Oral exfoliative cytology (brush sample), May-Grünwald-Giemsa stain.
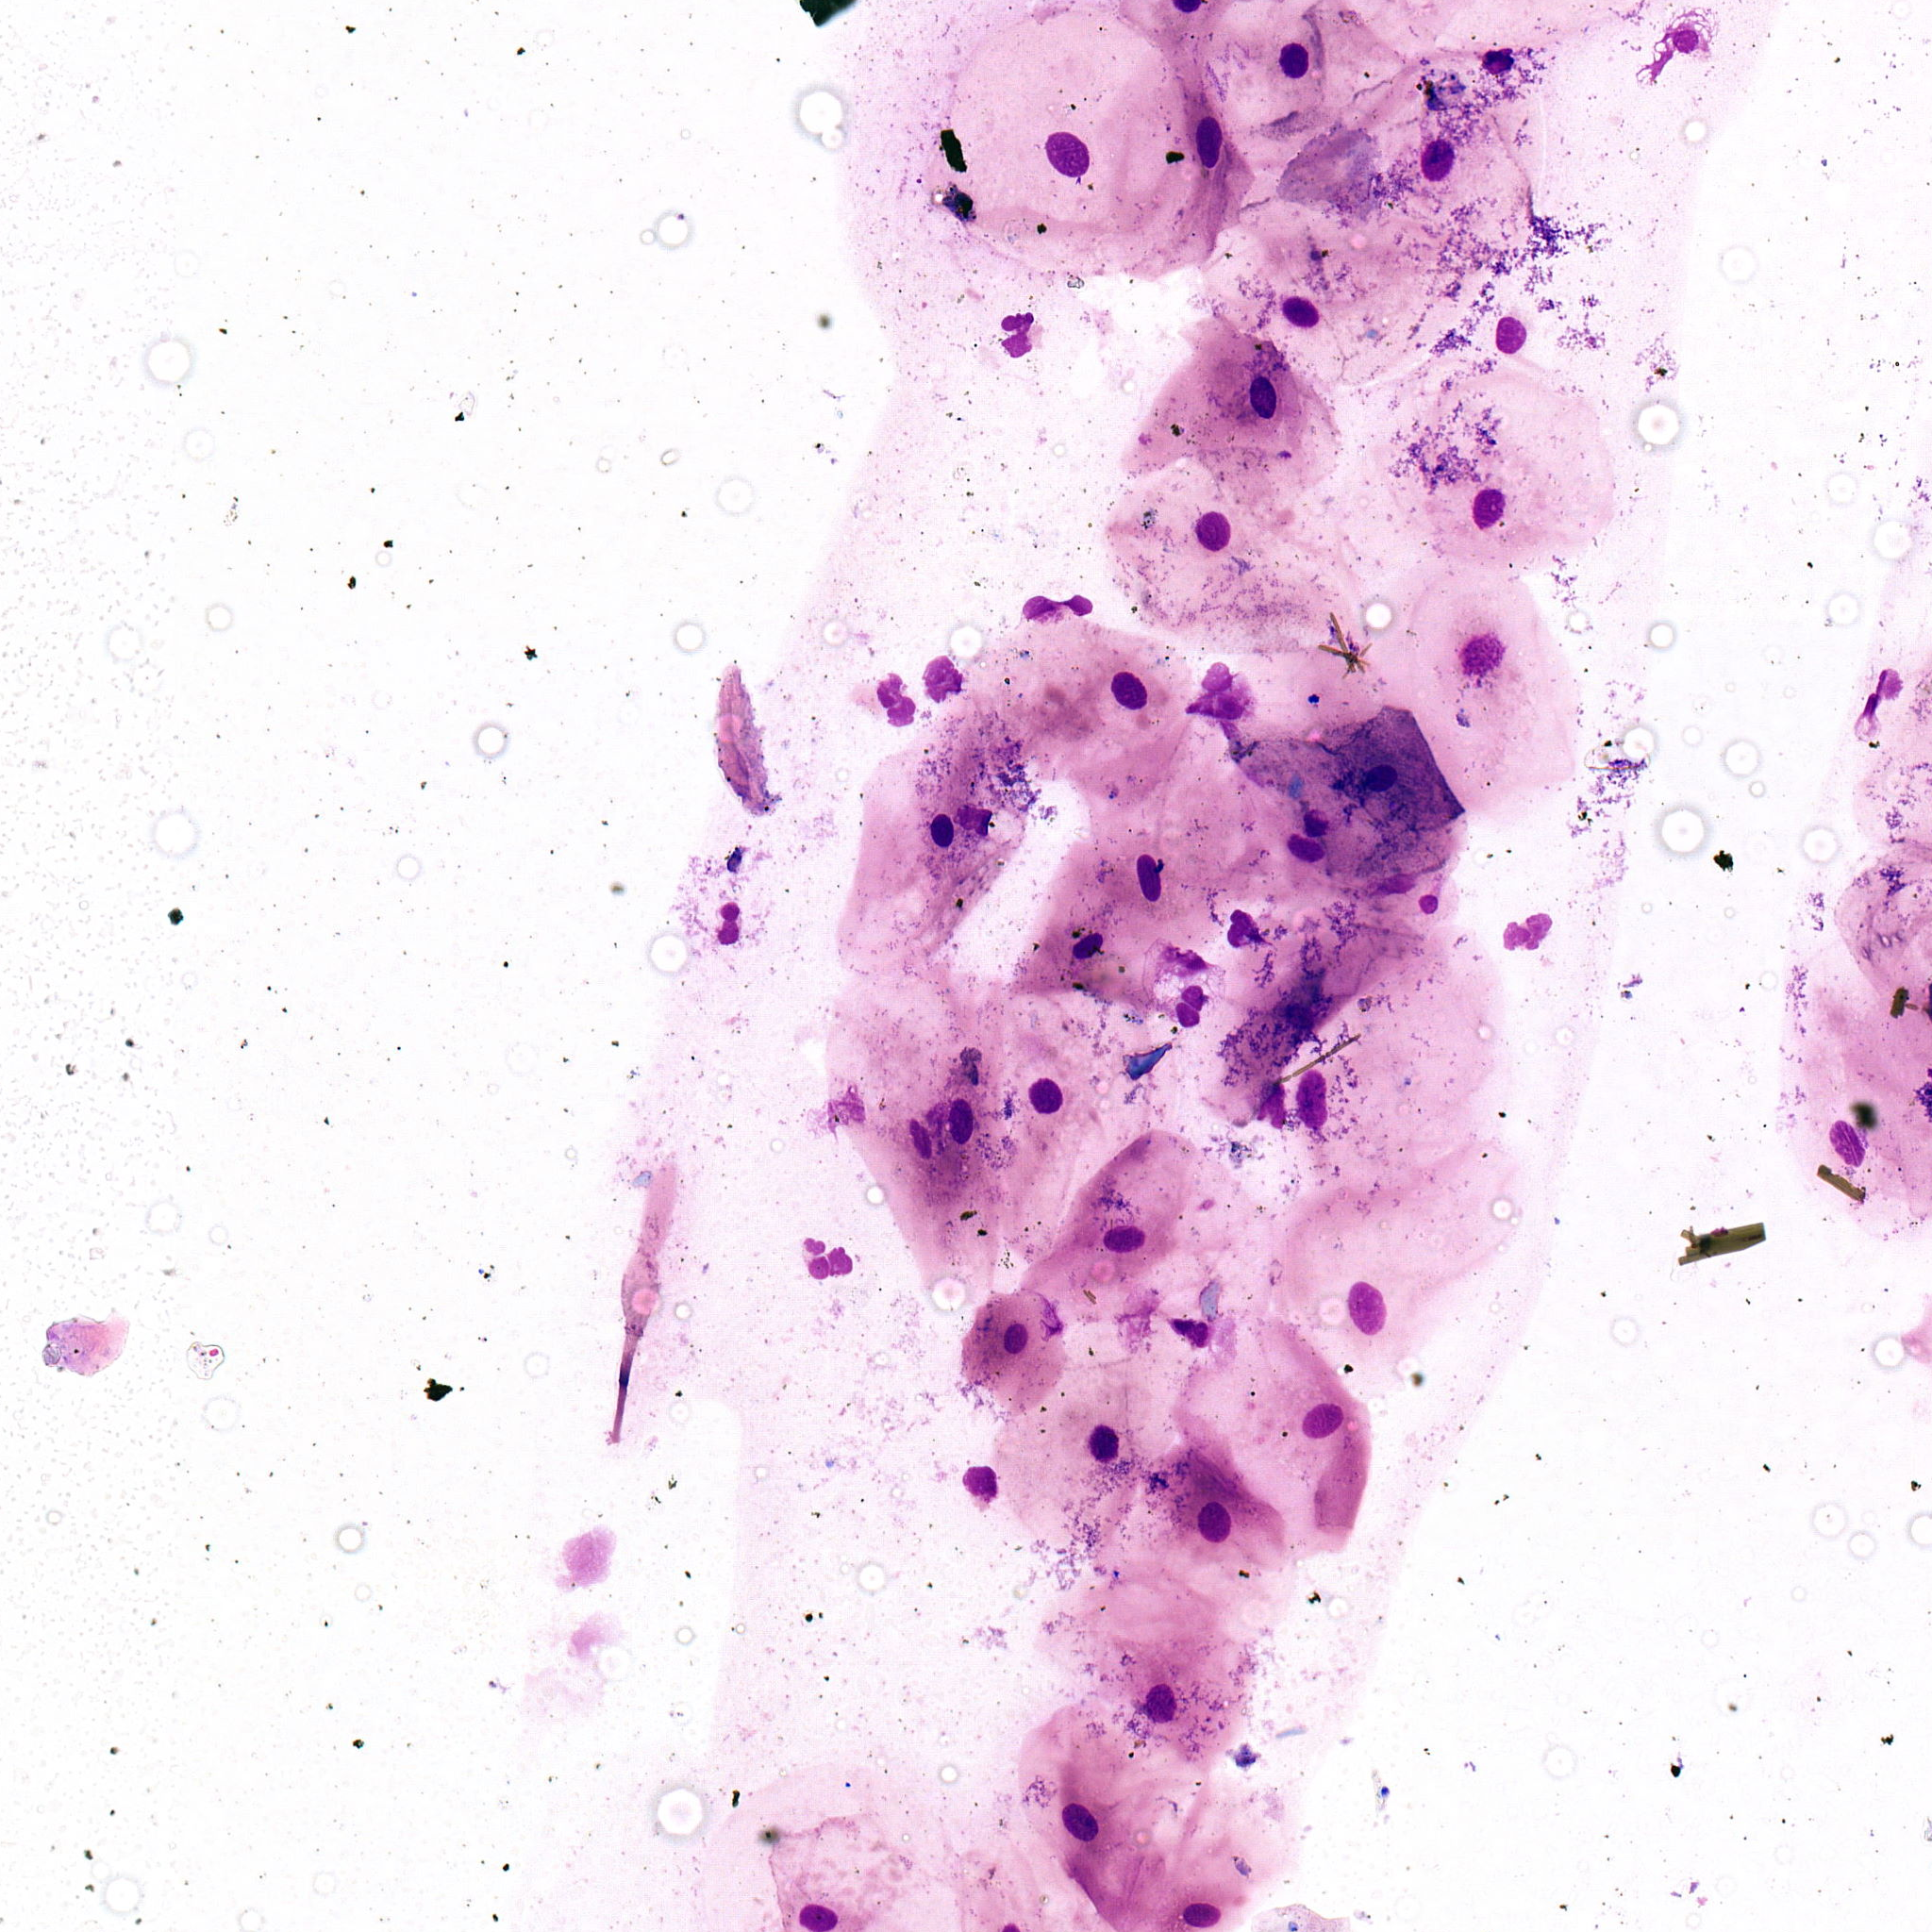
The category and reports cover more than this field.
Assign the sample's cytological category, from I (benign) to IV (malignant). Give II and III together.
Category I: benign squamous cells without atypia.
Patient's initial cytology report: Normal.
Review of this slide: NILM.
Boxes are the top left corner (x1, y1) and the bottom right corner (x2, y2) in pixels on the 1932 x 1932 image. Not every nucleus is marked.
Nuclei: x1=1278, y1=42, x2=1308, y2=77; x1=1044, y1=131, x2=1089, y2=177; x1=1421, y1=139, x2=1454, y2=180; x1=1281, y1=295, x2=1319, y2=327; x1=1249, y1=376, x2=1275, y2=418; x1=1473, y1=489, x2=1505, y2=529; x1=1193, y1=511, x2=1230, y2=550; x1=1457, y1=632, x2=1505, y2=676; x1=1110, y1=671, x2=1146, y2=709; x1=1365, y1=765, x2=1397, y2=791; x1=929, y1=813, x2=953, y2=846; x1=1286, y1=834, x2=1324, y2=862; x1=1136, y1=855, x2=1160, y2=901; x1=1073, y1=932, x2=1104, y2=958; x1=1028, y1=1078, x2=1062, y2=1113; x1=1295, y1=1069, x2=1327, y2=1130; x1=944, y1=1099, x2=974, y2=1143; x1=1828, y1=1120, x2=1864, y2=1166; x1=1103, y1=1225, x2=1144, y2=1252; x1=1347, y1=1281, x2=1385, y2=1334; x1=1003, y1=1323, x2=1026, y2=1353; x1=1302, y1=1403, x2=1343, y2=1438; x1=1088, y1=1424, x2=1118, y2=1462; x1=1197, y1=1502, x2=1230, y2=1541; x1=1144, y1=1684, x2=1176, y2=1723; x1=1061, y1=1803, x2=1098, y2=1840; x1=1183, y1=1903, x2=1220, y2=1926; x1=799, y1=1904, x2=838, y2=1931